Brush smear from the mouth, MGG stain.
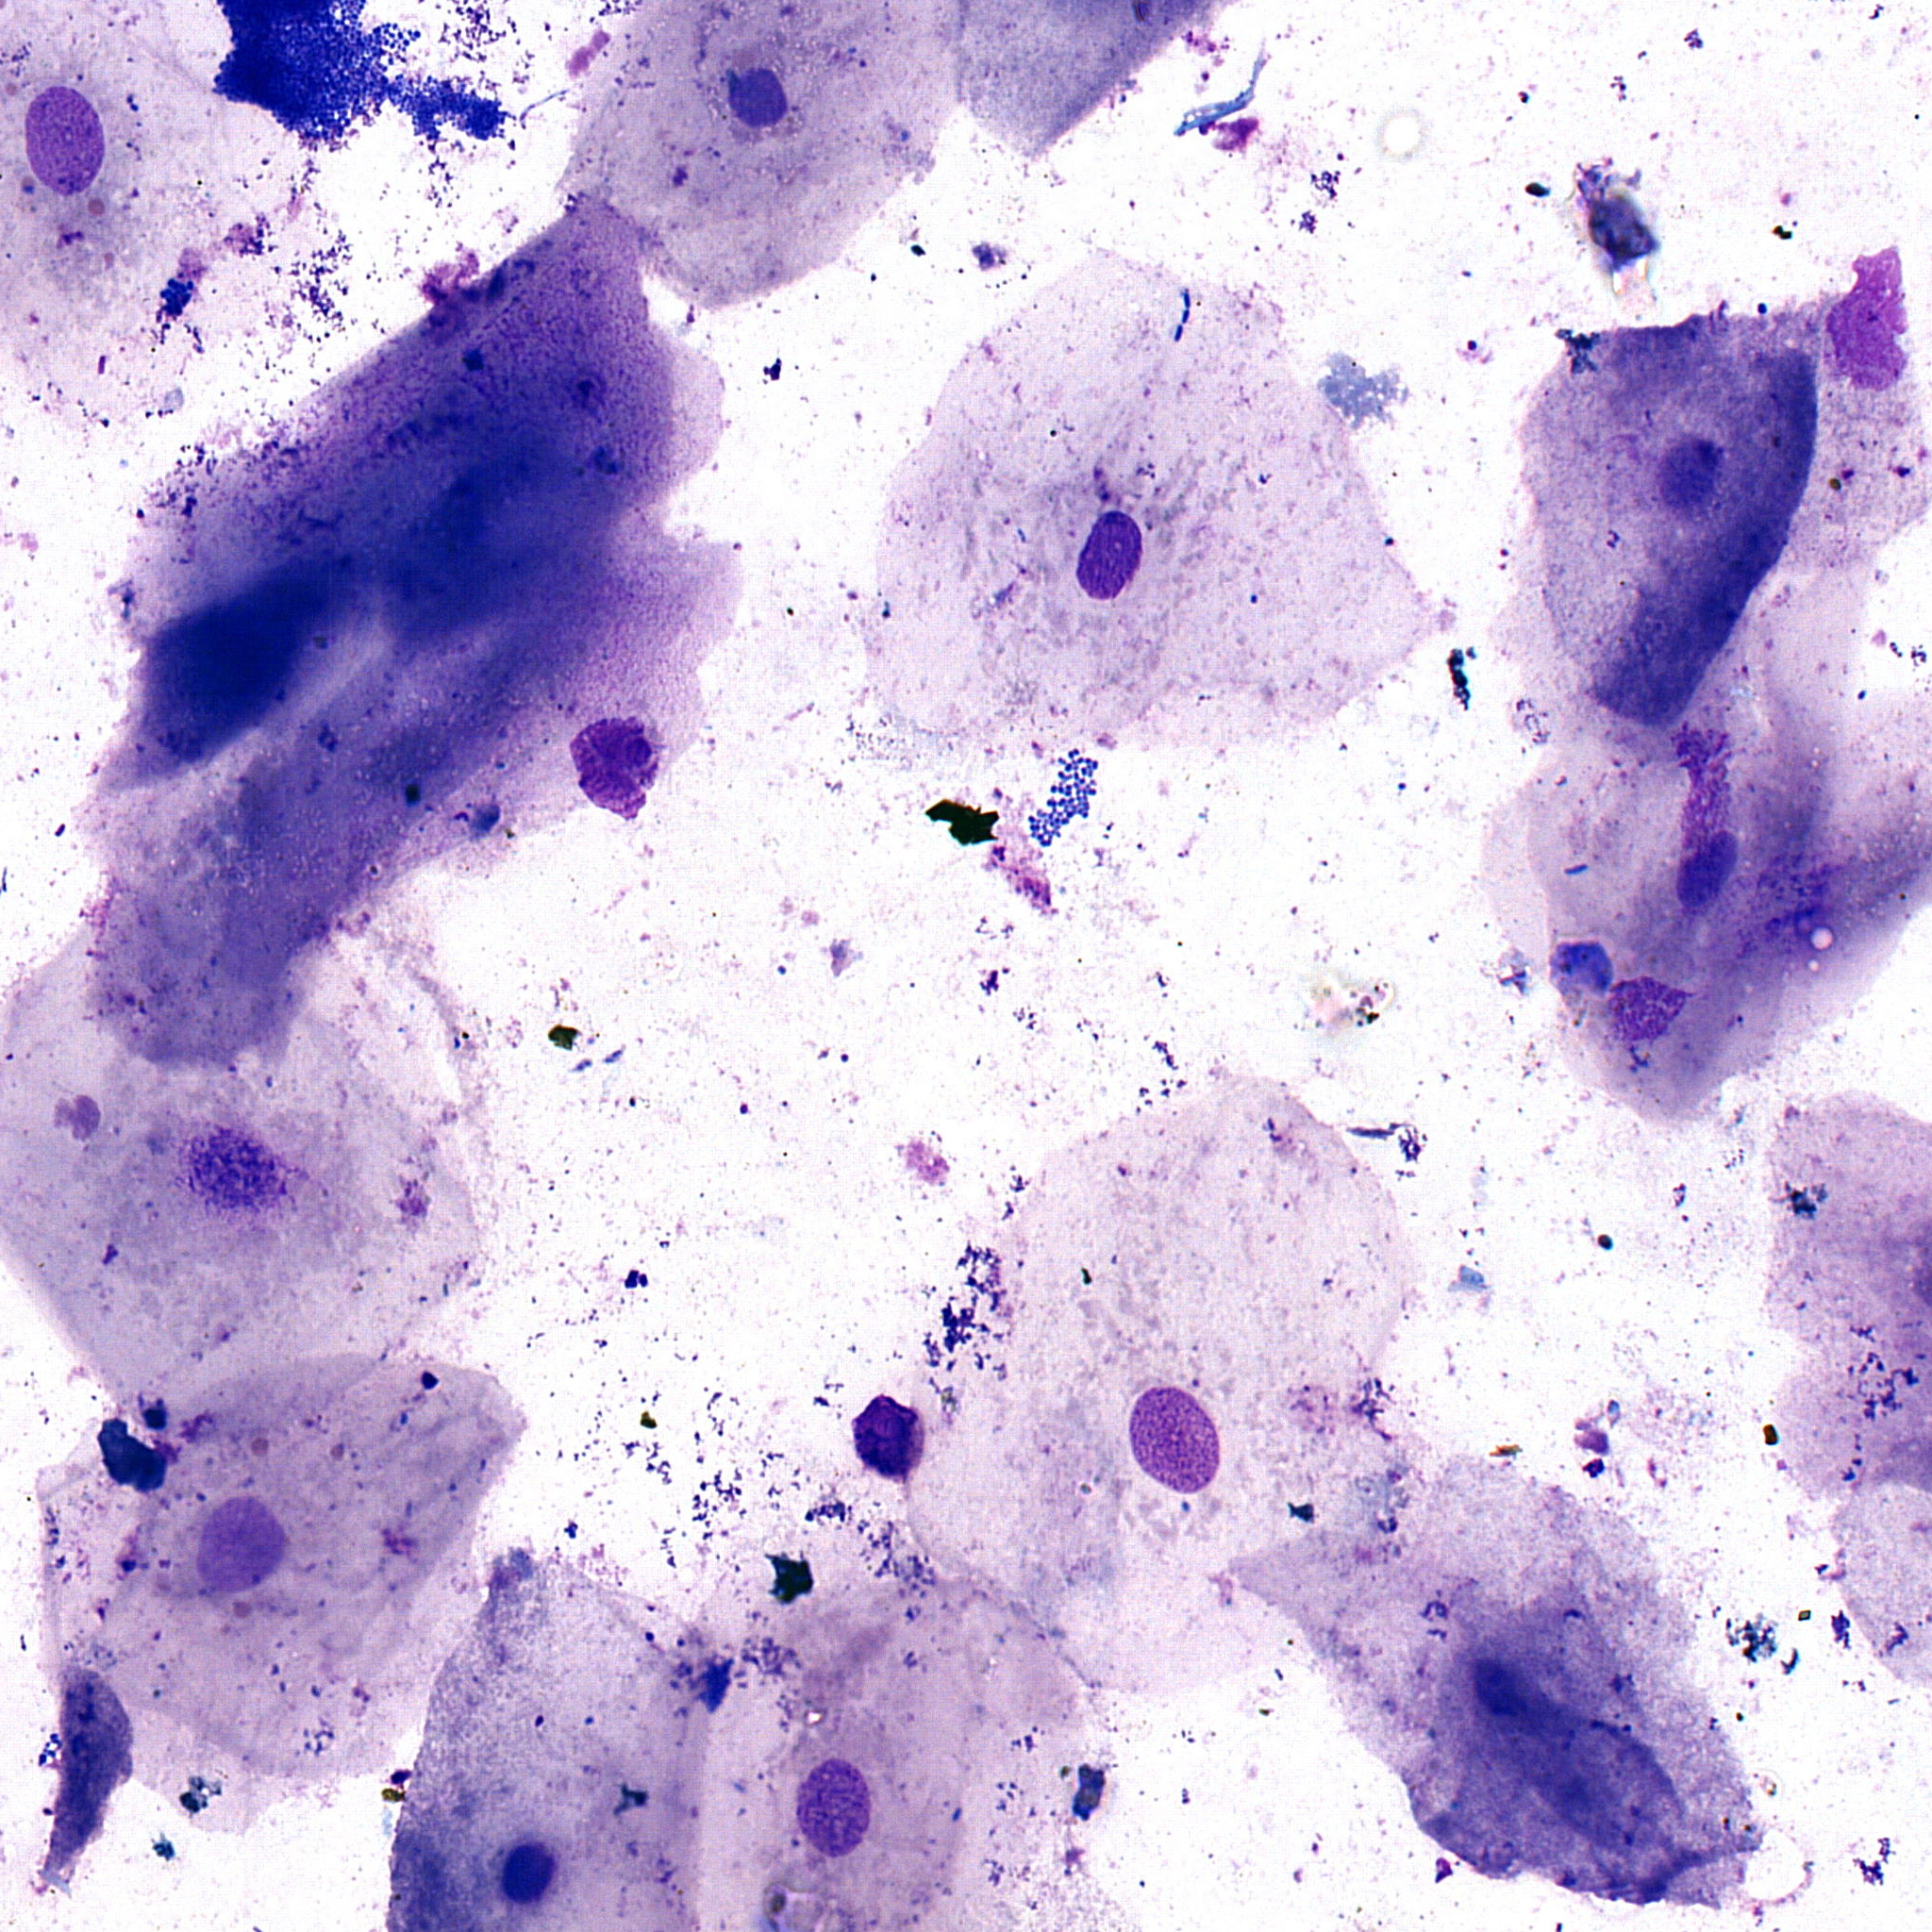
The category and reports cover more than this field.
Sample category I (scale I to IV): benign squamous cells without atypia.
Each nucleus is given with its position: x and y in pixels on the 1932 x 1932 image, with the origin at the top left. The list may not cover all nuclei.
Nuclei: x=757, y=96; x=66, y=141; x=1690, y=473; x=1109, y=556; x=1707, y=870; x=1645, y=1010; x=235, y=1171; x=1174, y=1438; x=241, y=1544; x=1494, y=1685; x=833, y=1809; x=527, y=1874
Original report on the patient: Normal.
Later read of this slide: NILM.